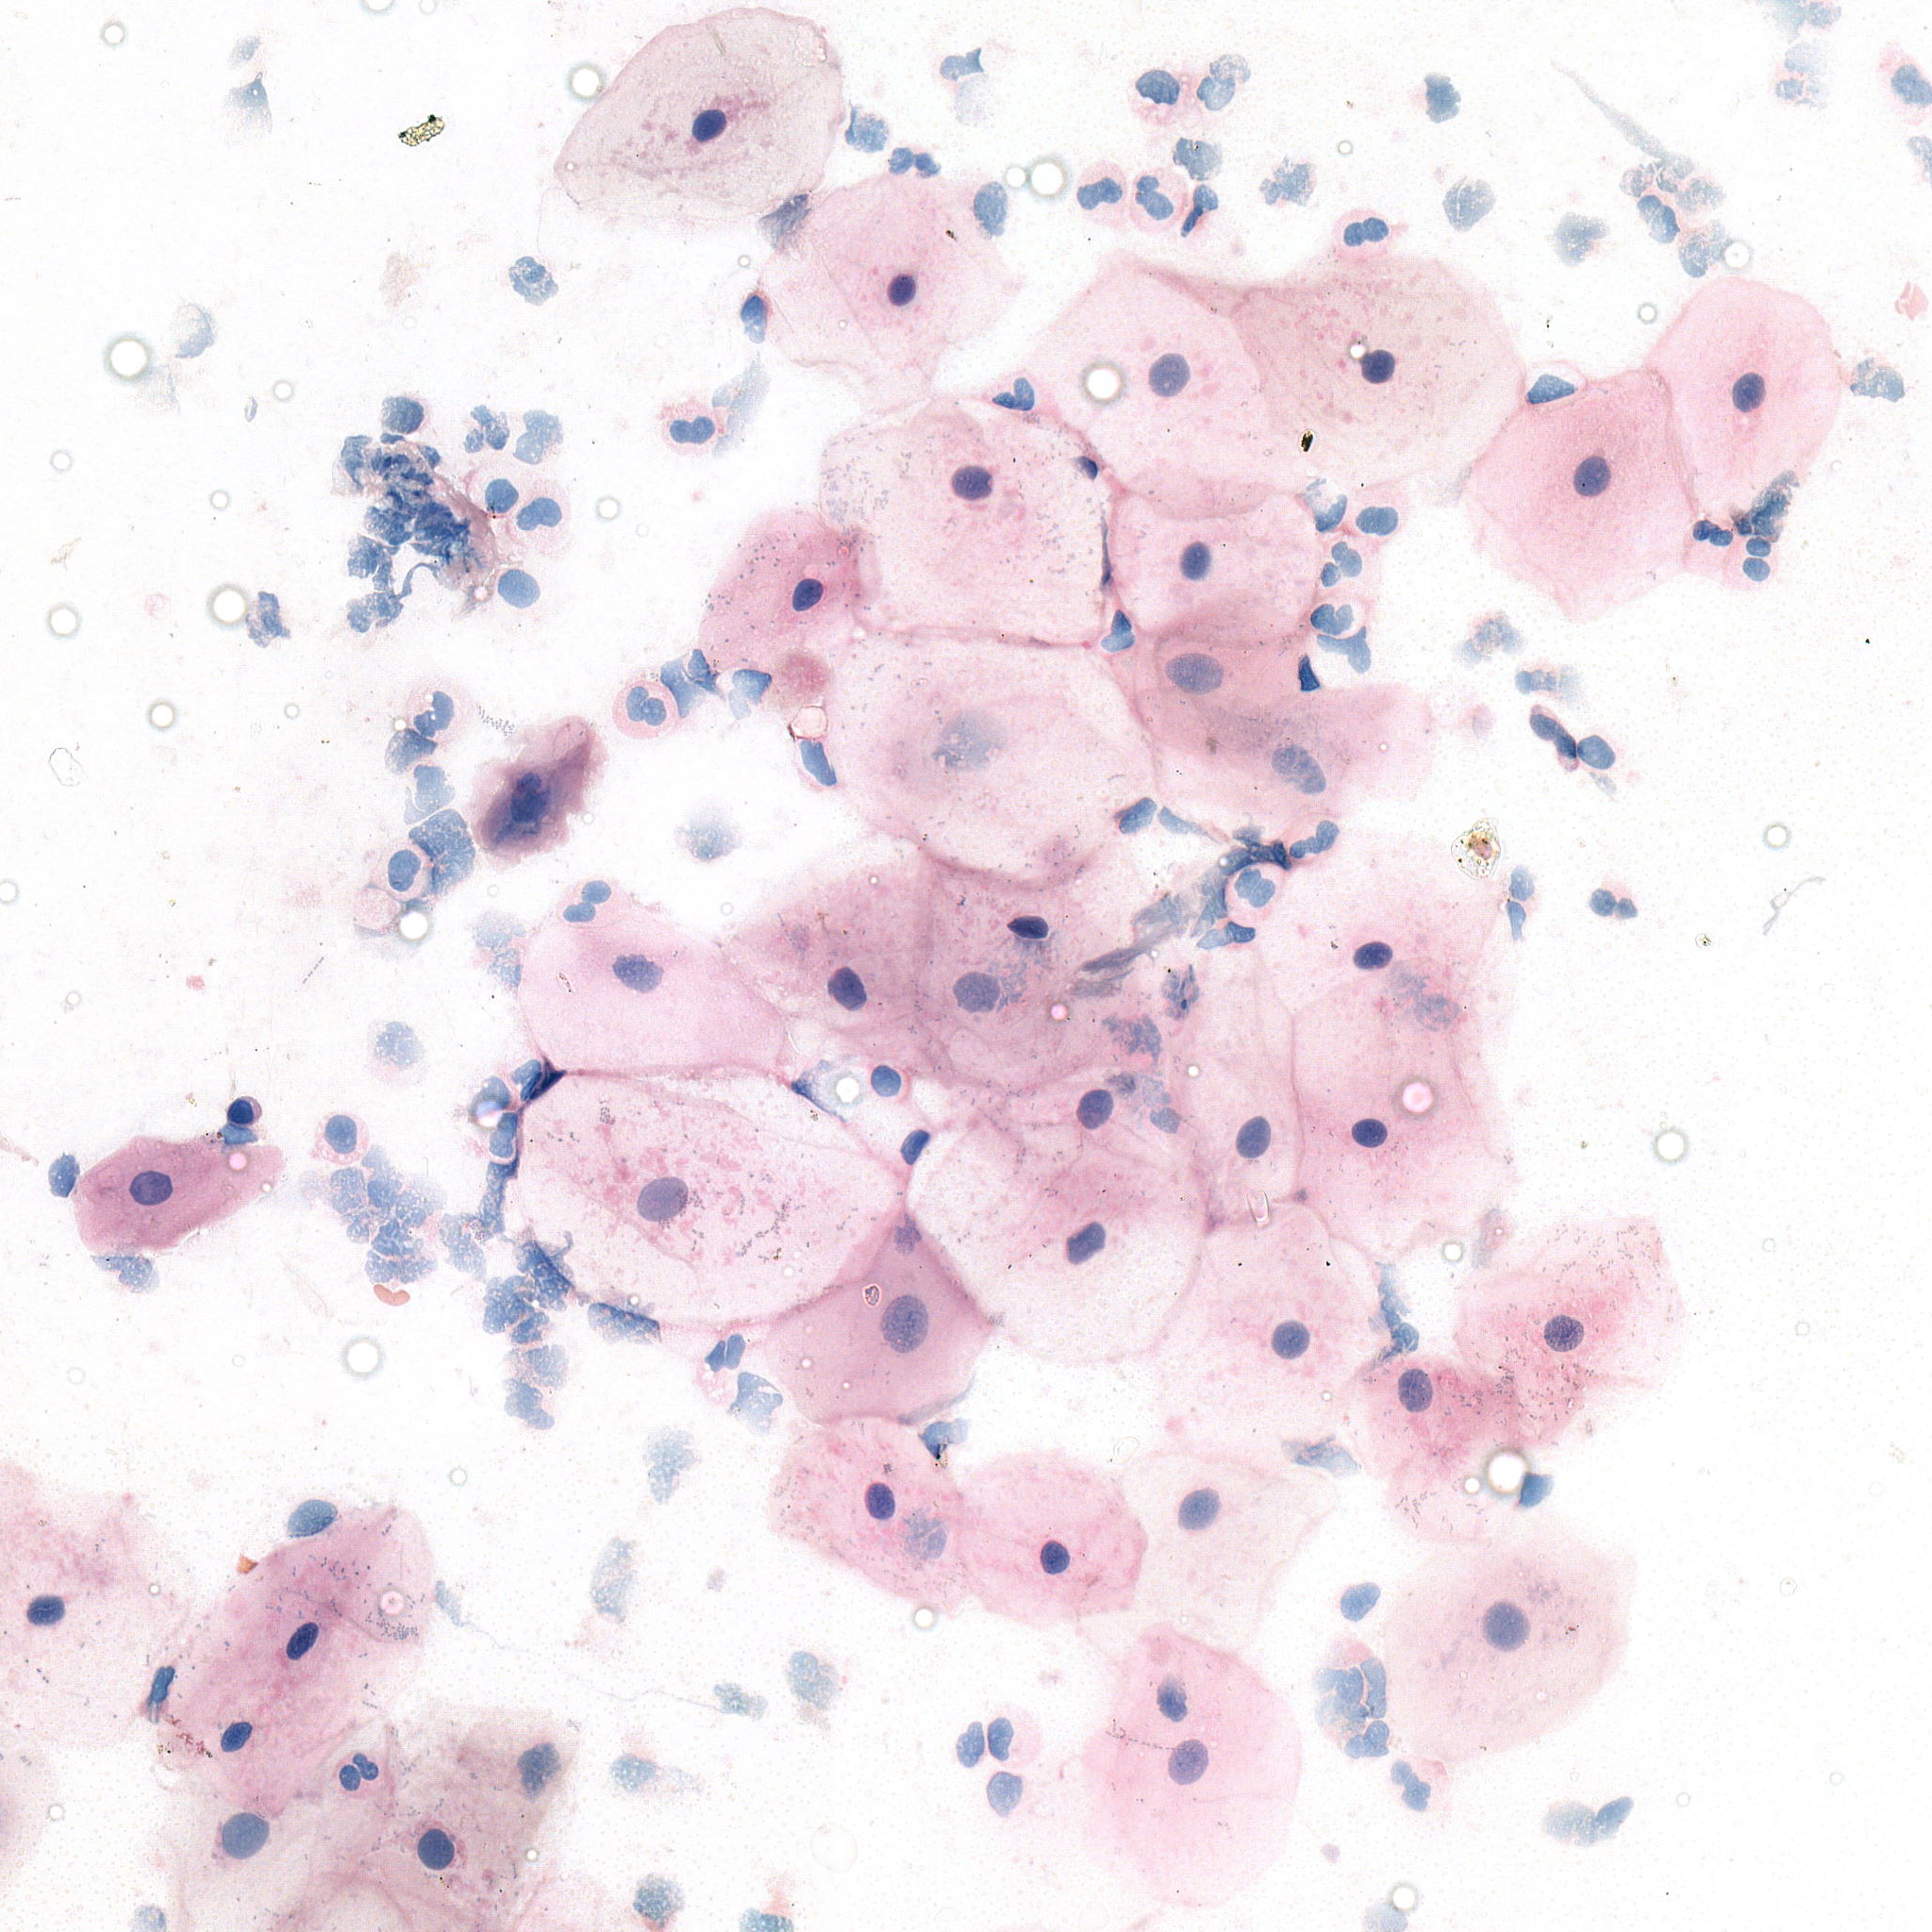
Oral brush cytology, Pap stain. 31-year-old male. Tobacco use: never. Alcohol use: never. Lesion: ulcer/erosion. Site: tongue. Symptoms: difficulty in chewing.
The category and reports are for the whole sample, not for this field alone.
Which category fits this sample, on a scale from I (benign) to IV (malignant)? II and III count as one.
Category II or III: changes from mild to suspicious, short of a definite malignant diagnosis.
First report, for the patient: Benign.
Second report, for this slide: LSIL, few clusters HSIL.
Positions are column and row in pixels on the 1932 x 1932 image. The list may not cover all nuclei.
Nuclei: column 709, row 125; column 902, row 290; column 1379, row 366; column 1169, row 375; column 1748, row 392; column 1592, row 476; column 971, row 484; column 1377, row 520; column 1195, row 560; column 807, row 594; column 1194, row 673; column 1299, row 769; column 529, row 798; column 404, row 870; column 1028, row 927; column 1373, row 956; column 637, row 974; column 847, row 988; column 977, row 993; column 886, row 1081; column 1095, row 1109; column 1369, row 1133; column 1253, row 1137; column 915, row 1147; column 150, row 1188; column 662, row 1199; column 1085, row 1243; column 905, row 1324; column 1563, row 1333; column 1290, row 1340; column 1415, row 1390; column 880, row 1501; column 1199, row 1508; column 1055, row 1557; column 1362, row 1601; column 45, row 1609; column 1506, row 1626; column 302, row 1641; column 1172, row 1699; column 236, row 1736; column 1188, row 1762; column 350, row 1778; column 245, row 1836; column 435, row 1849